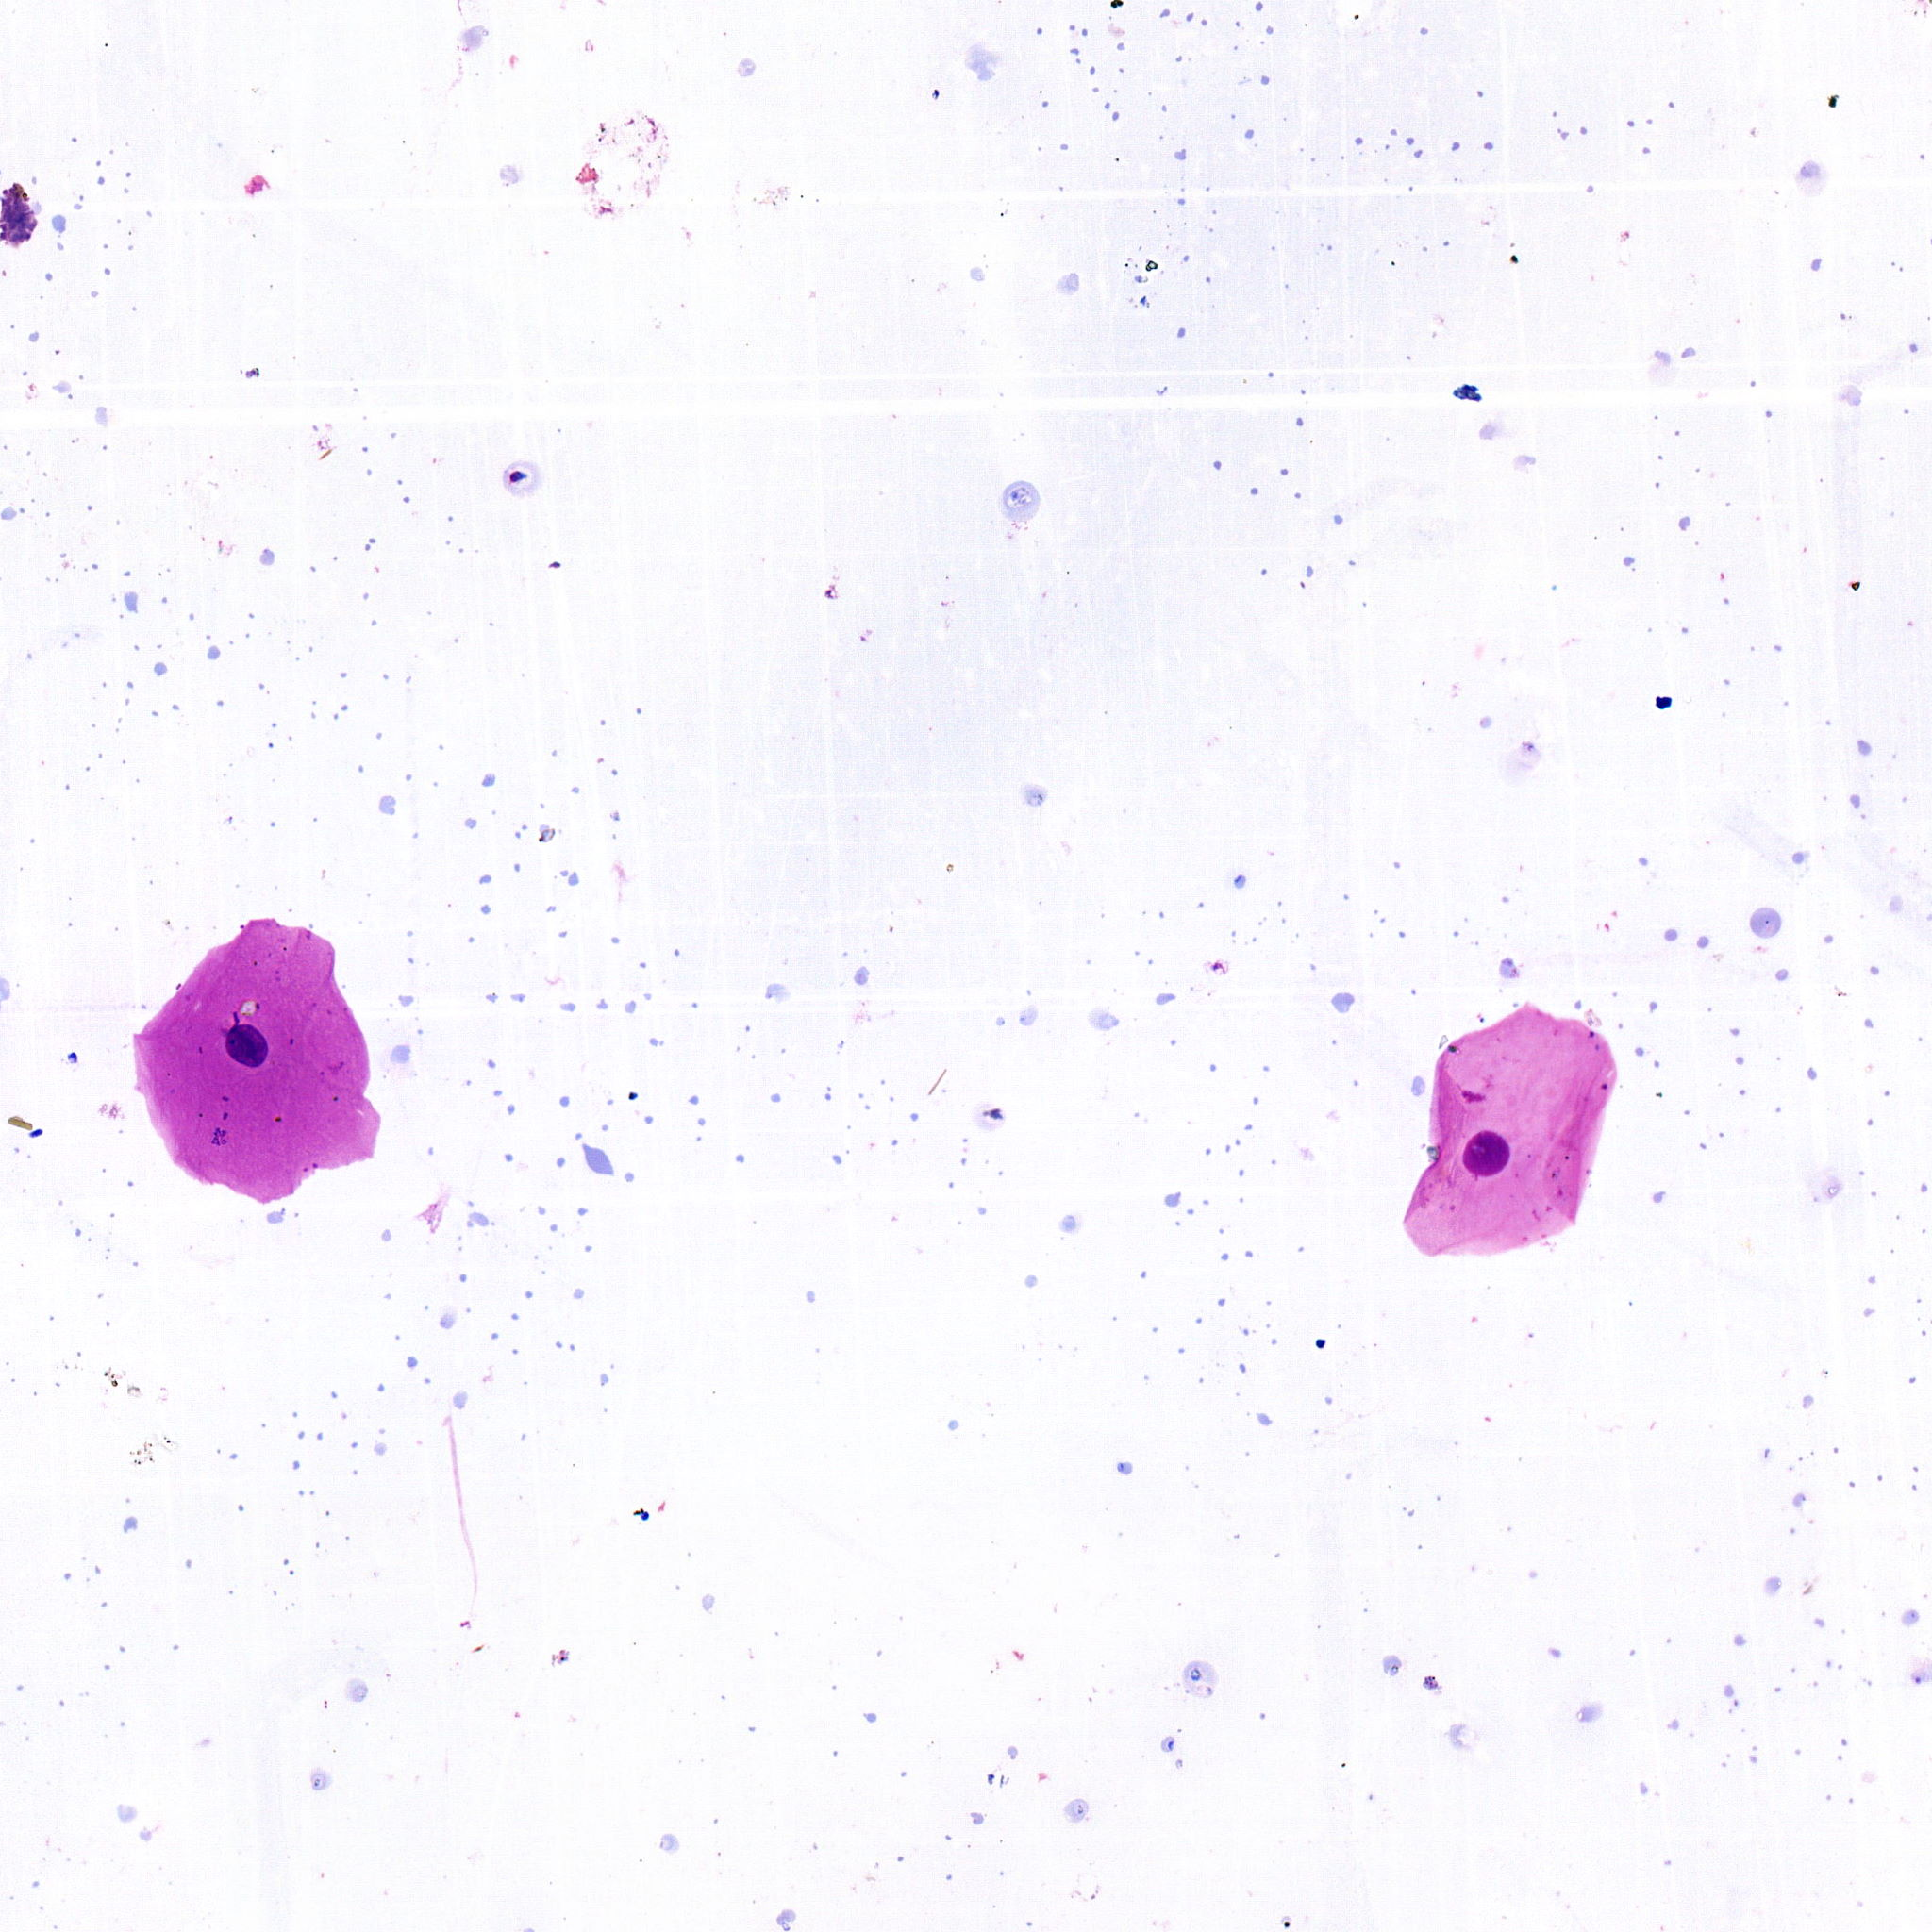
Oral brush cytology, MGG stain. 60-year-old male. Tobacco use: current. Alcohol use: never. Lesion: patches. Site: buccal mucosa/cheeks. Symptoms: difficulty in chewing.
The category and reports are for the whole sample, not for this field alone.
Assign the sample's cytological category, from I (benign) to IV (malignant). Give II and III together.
Category I: benign squamous cells without atypia.
First report, for the patient: Normal.
Second report, for this slide: NILM.
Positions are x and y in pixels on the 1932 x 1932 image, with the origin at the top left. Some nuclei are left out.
Nuclei: x=247, y=1046; x=1486, y=1155